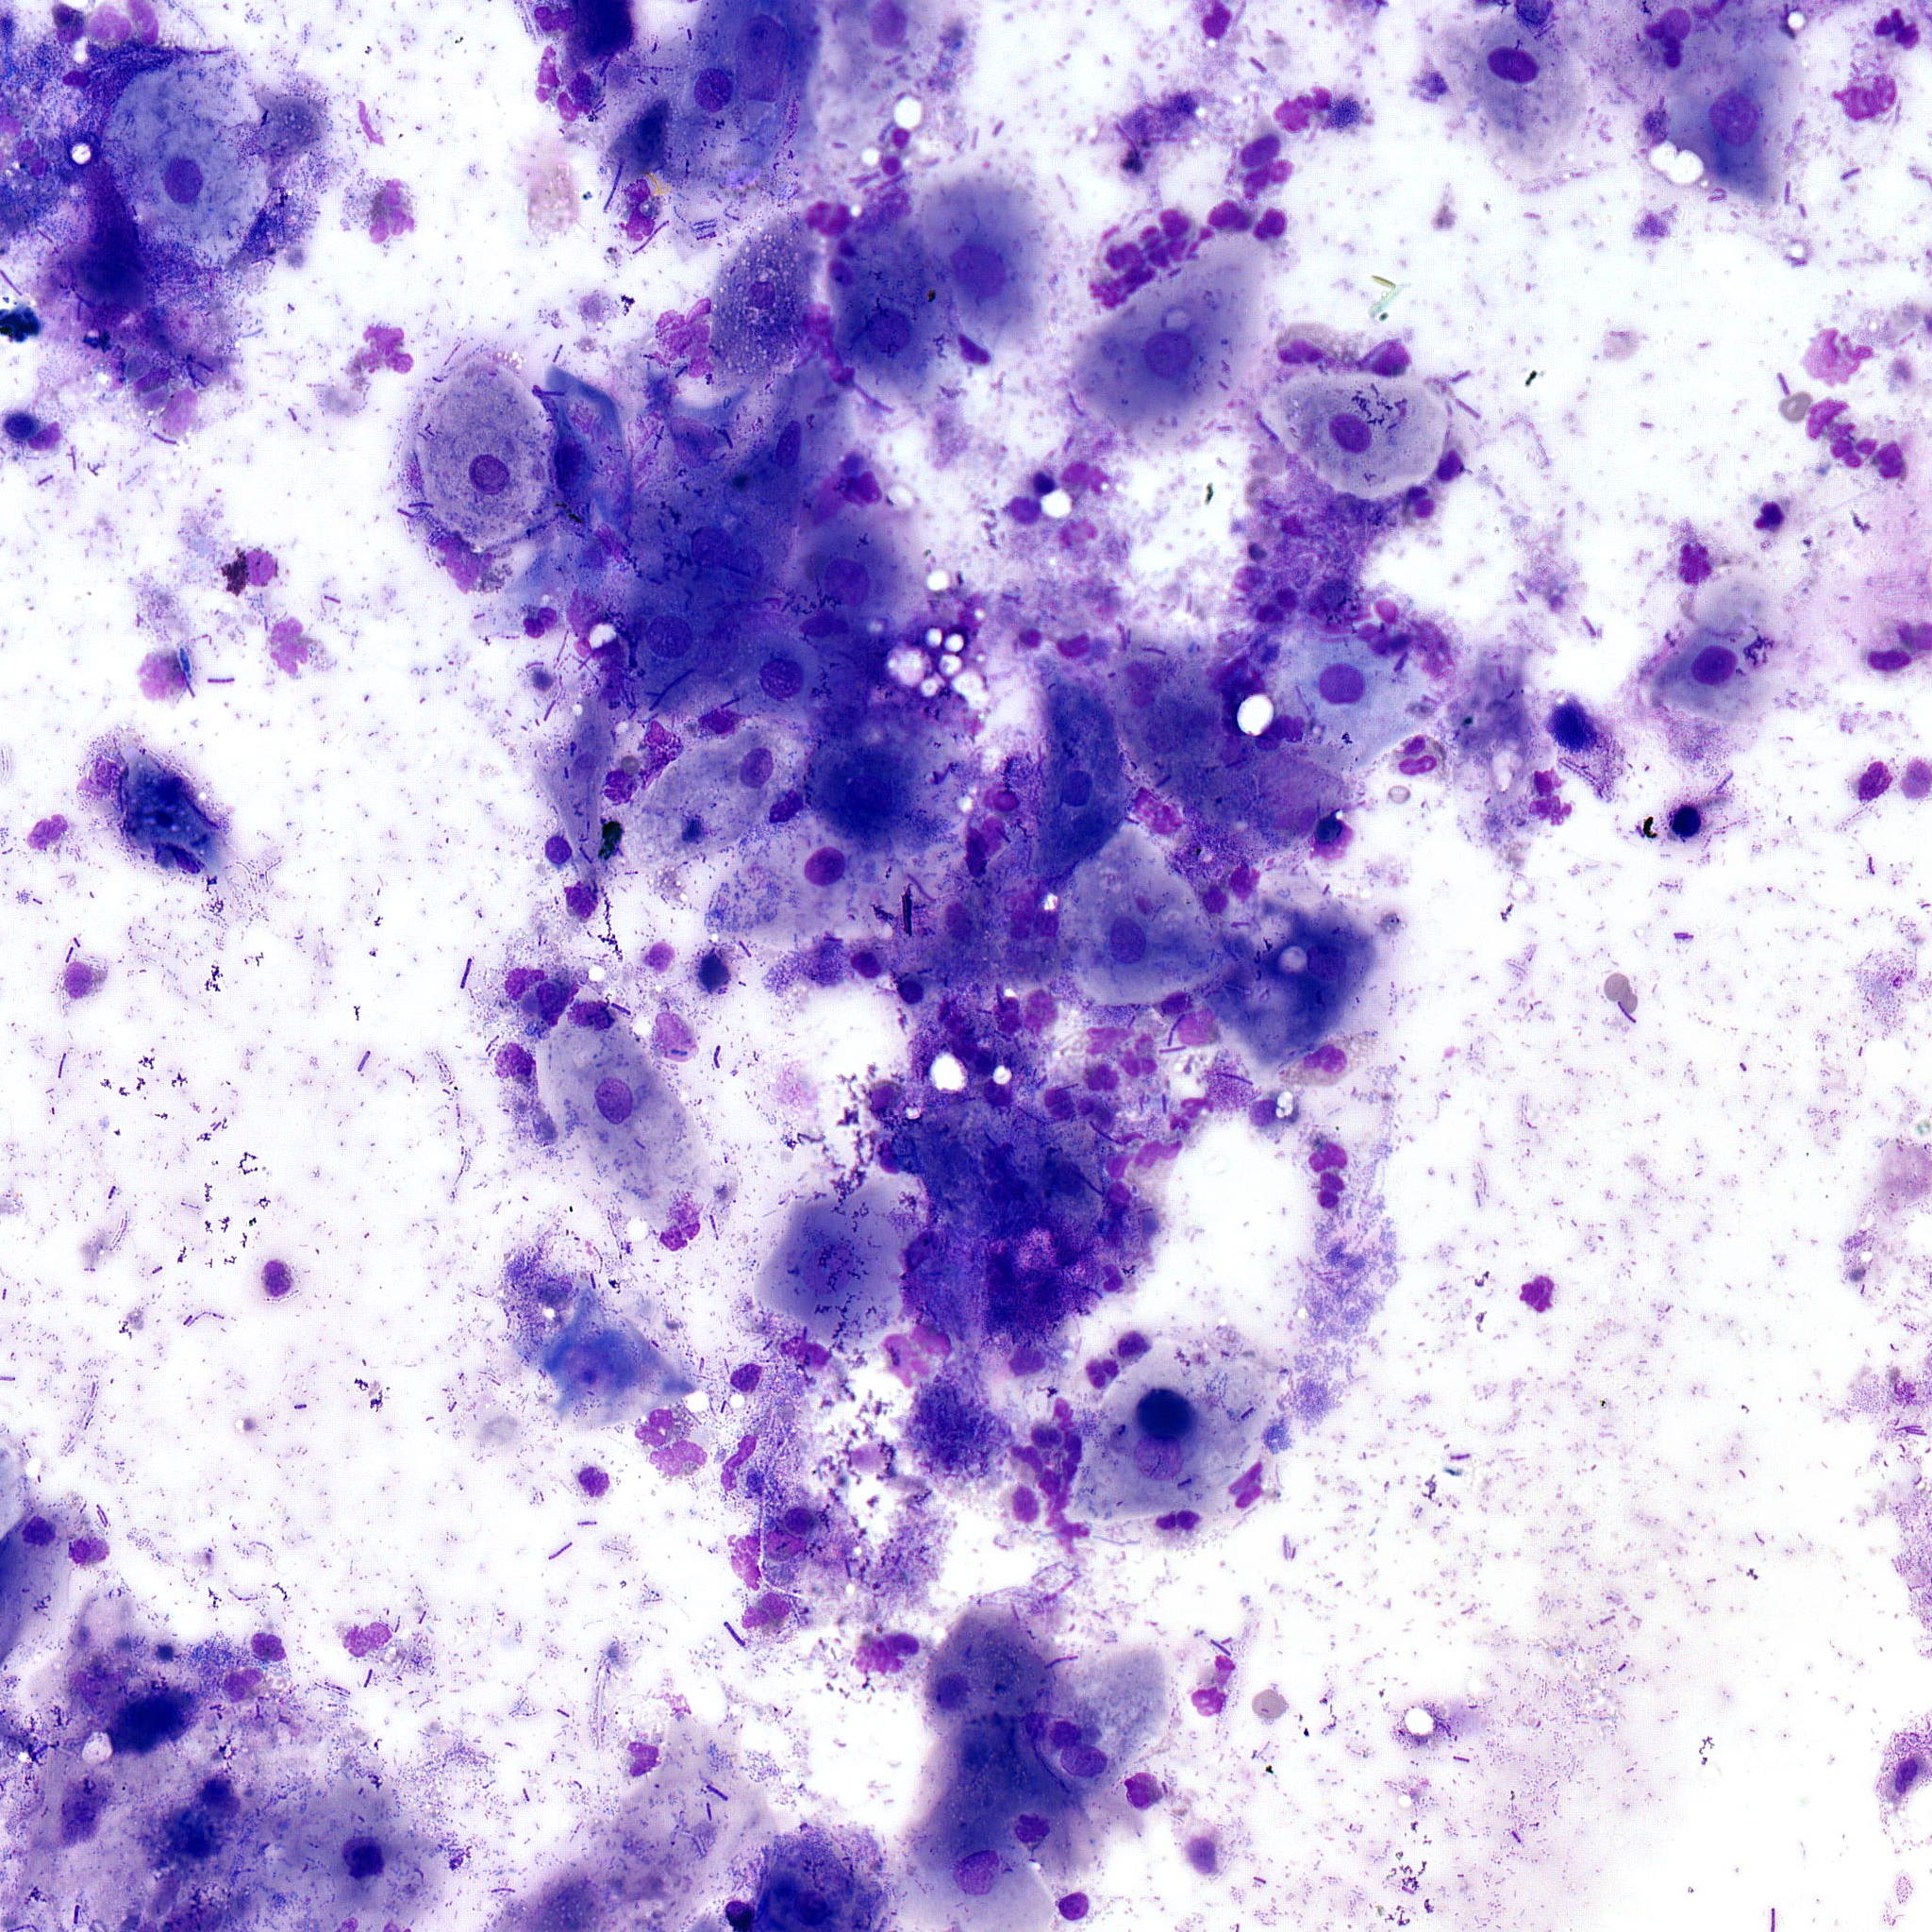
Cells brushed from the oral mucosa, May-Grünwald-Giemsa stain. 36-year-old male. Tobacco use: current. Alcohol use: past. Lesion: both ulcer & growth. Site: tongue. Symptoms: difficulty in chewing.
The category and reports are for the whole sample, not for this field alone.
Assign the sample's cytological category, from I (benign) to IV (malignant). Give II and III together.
Category II or III: changes from mild to suspicious, short of a definite malignant diagnosis.
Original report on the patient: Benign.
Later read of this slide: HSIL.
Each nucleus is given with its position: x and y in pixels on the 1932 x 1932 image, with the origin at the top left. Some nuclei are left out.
Nuclei: x=763, y=59; x=1513, y=66; x=713, y=90; x=1734, y=117; x=183, y=180; x=979, y=270; x=889, y=331; x=1168, y=355; x=1350, y=433; x=694, y=441; x=788, y=442; x=489, y=474; x=713, y=548; x=748, y=568; x=845, y=582; x=670, y=637; x=1715, y=664; x=782, y=678; x=1341, y=683; x=757, y=768; x=1077, y=790; x=824, y=867; x=1127, y=941; x=866, y=966; x=911, y=993; x=615, y=1100; x=1158, y=1457; x=1065, y=1734; x=1083, y=1759; x=360, y=1854; x=980, y=1873; x=1074, y=1906; x=811, y=1907